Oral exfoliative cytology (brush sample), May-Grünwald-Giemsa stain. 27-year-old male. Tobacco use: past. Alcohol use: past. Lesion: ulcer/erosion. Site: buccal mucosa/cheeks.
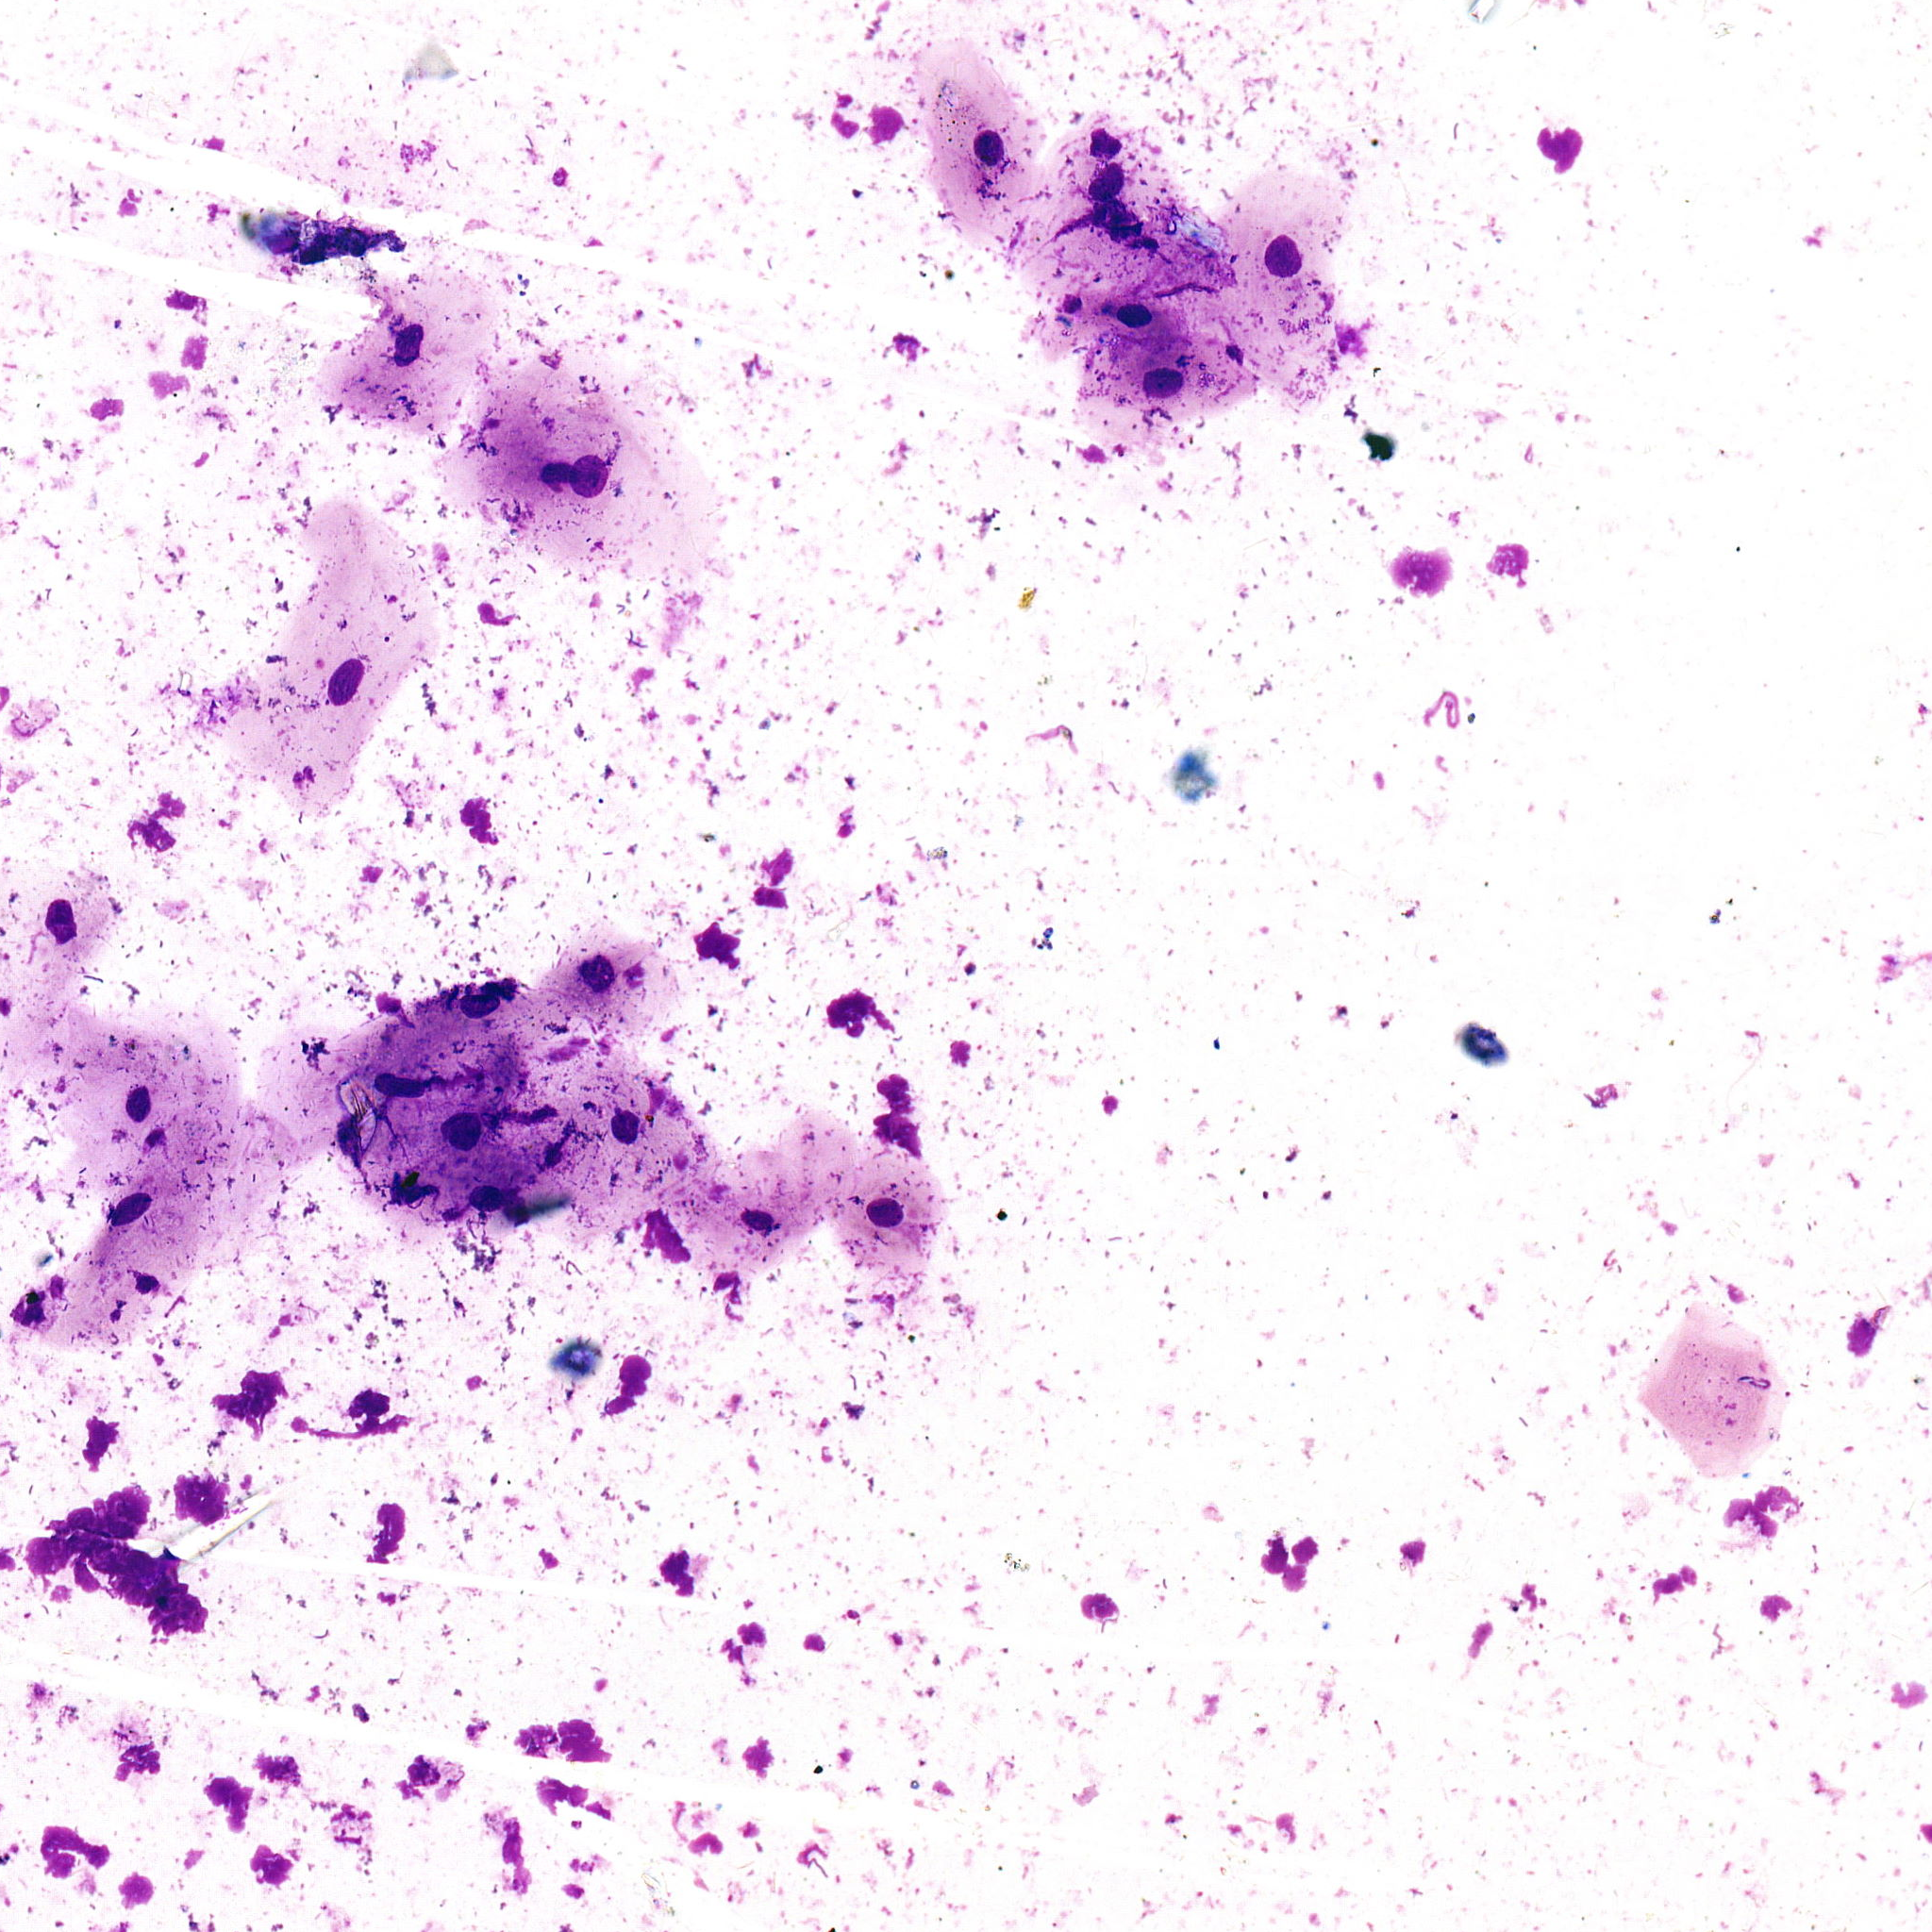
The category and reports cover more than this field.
Cytological category of the sample: I of IV, normal or benign squamous epithelial cells, no cytological atypia.
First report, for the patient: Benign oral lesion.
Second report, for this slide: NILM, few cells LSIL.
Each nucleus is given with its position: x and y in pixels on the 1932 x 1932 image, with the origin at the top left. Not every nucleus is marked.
Nuclei: x=988, y=148; x=1107, y=182; x=1283, y=257; x=1134, y=316; x=408, y=345; x=1163, y=384; x=589, y=476; x=347, y=682; x=61, y=921; x=597, y=974; x=479, y=1007; x=400, y=1086; x=139, y=1104; x=625, y=1125; x=461, y=1132; x=486, y=1198; x=131, y=1209; x=885, y=1212; x=757, y=1220